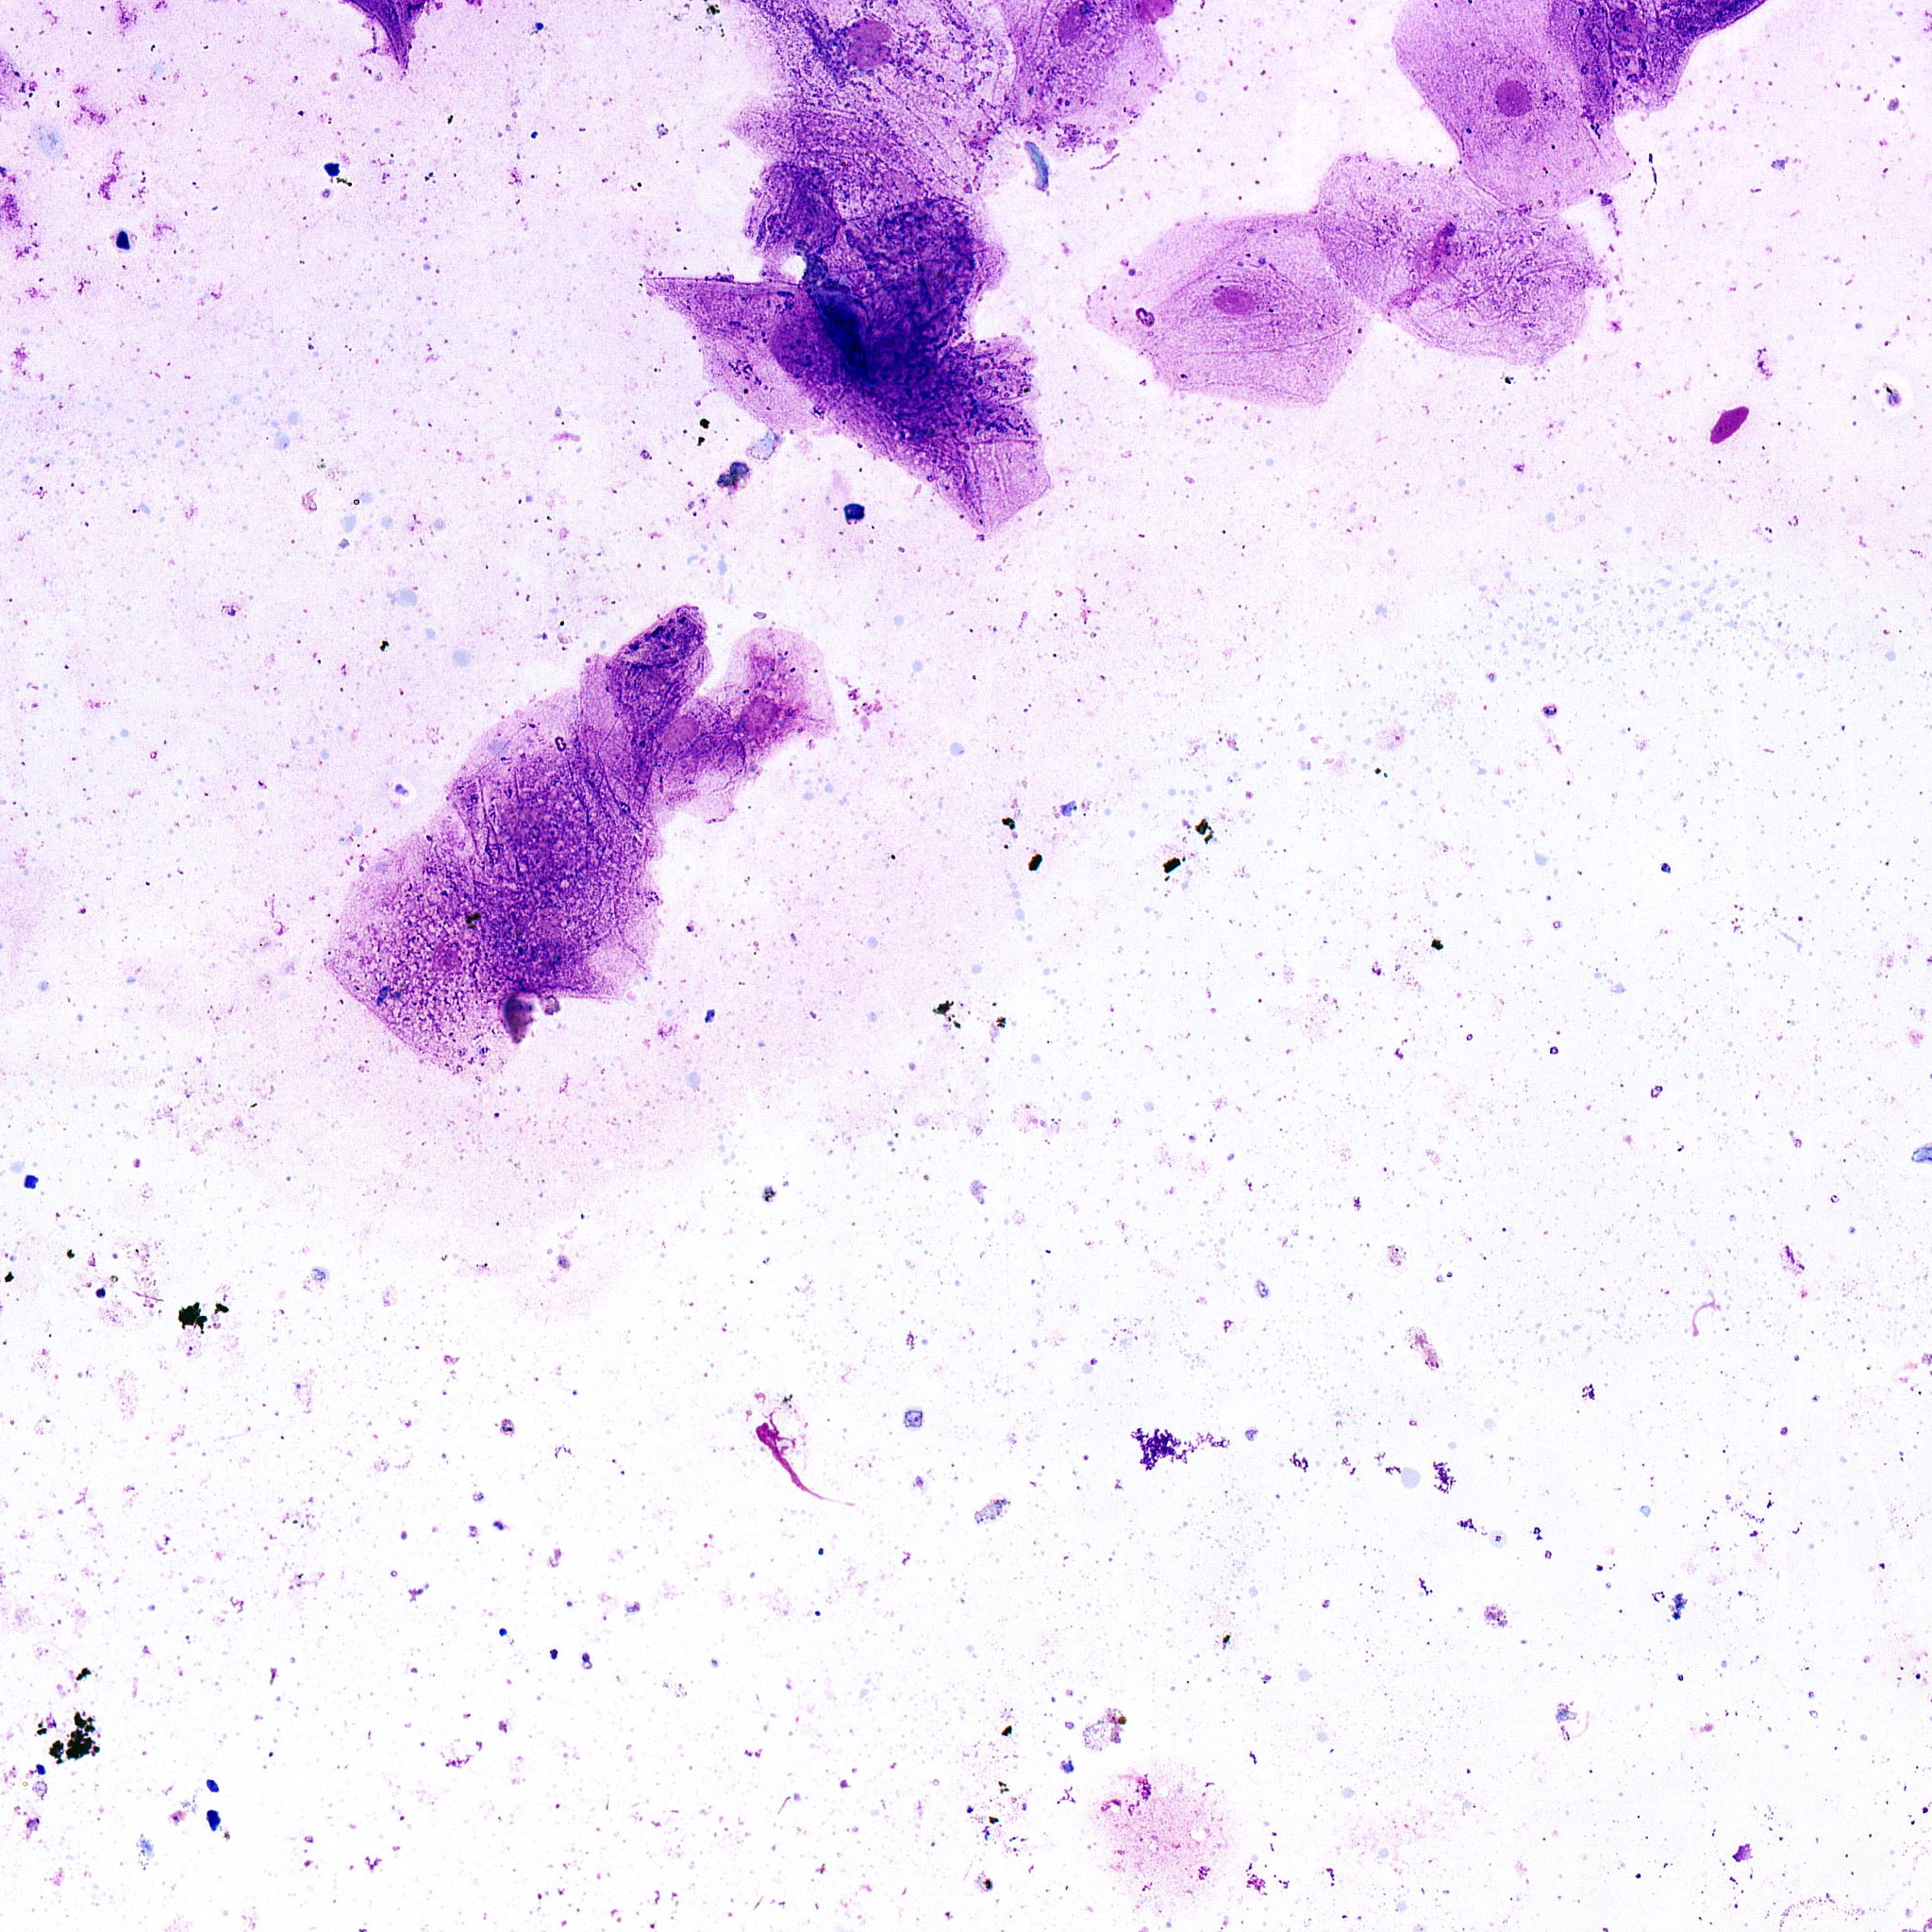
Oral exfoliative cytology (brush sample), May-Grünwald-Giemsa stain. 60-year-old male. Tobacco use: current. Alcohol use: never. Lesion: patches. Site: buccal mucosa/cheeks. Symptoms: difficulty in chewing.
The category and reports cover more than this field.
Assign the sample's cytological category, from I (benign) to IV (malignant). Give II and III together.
Category I: normal or benign squamous epithelial cells, no cytological atypia.
Patient's initial cytology report: Normal.
Review of this slide: NILM.
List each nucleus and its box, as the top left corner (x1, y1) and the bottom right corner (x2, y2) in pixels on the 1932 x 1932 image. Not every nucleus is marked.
Nuclei: x1=1058, y1=0, x2=1092, y2=46; x1=1614, y1=15, x2=1644, y2=47; x1=847, y1=19, x2=891, y2=69; x1=1495, y1=80, x2=1532, y2=116; x1=1414, y1=236, x2=1462, y2=281; x1=1212, y1=286, x2=1257, y2=313; x1=743, y1=696, x2=776, y2=734; x1=665, y1=715, x2=696, y2=746; x1=431, y1=946, x2=458, y2=972